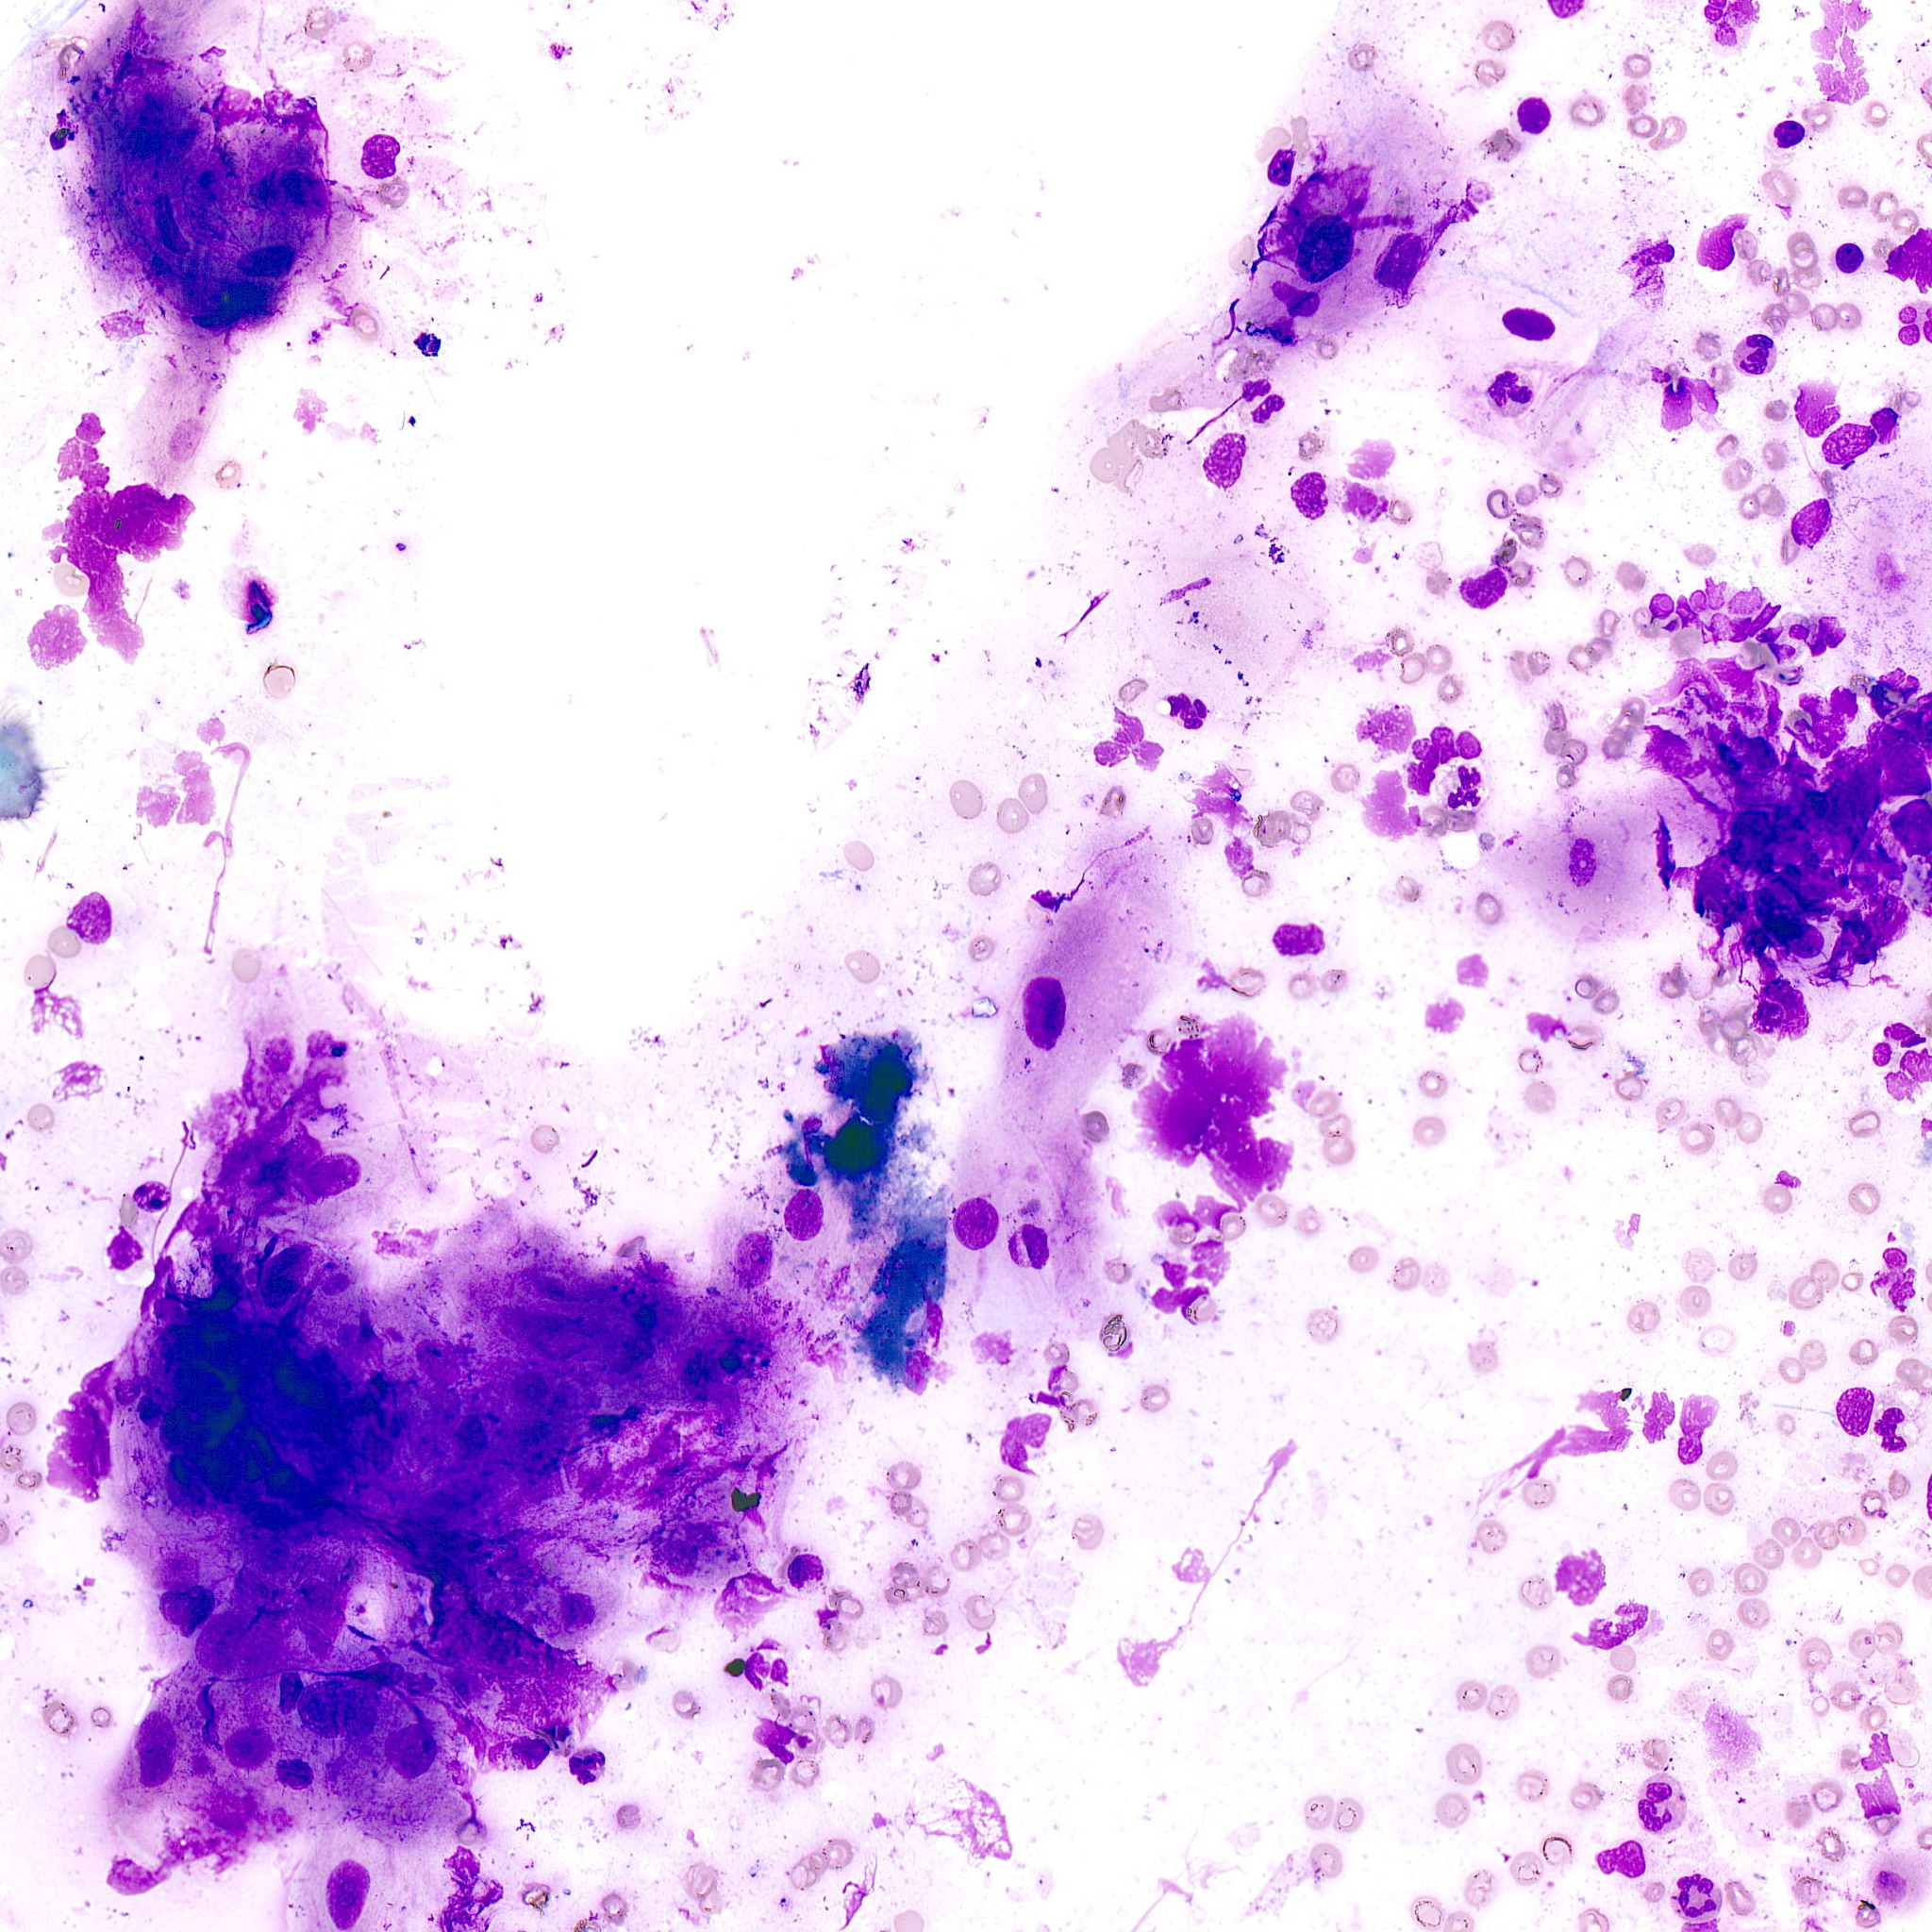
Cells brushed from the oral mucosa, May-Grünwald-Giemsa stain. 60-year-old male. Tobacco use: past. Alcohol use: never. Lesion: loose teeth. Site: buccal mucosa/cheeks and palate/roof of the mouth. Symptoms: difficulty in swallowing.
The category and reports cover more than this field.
The sample was graded category IV on a scale from I to IV: malignant cells.
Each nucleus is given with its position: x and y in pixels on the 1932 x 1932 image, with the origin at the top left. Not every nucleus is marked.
Nuclei: x=1324, y=250; x=266, y=261; x=1583, y=862; x=1044, y=1013; x=803, y=1214; x=975, y=1224; x=754, y=1261; x=220, y=1642; x=338, y=1709; x=248, y=1749; x=155, y=1749; x=410, y=1752; x=348, y=1895
Patient's initial cytology report: Squamous cell carcinoma with chronic ulceration and acute chronic inflammation.
Review of this slide: Malignant cells, binucleation, bizarre nucleus; SCC.